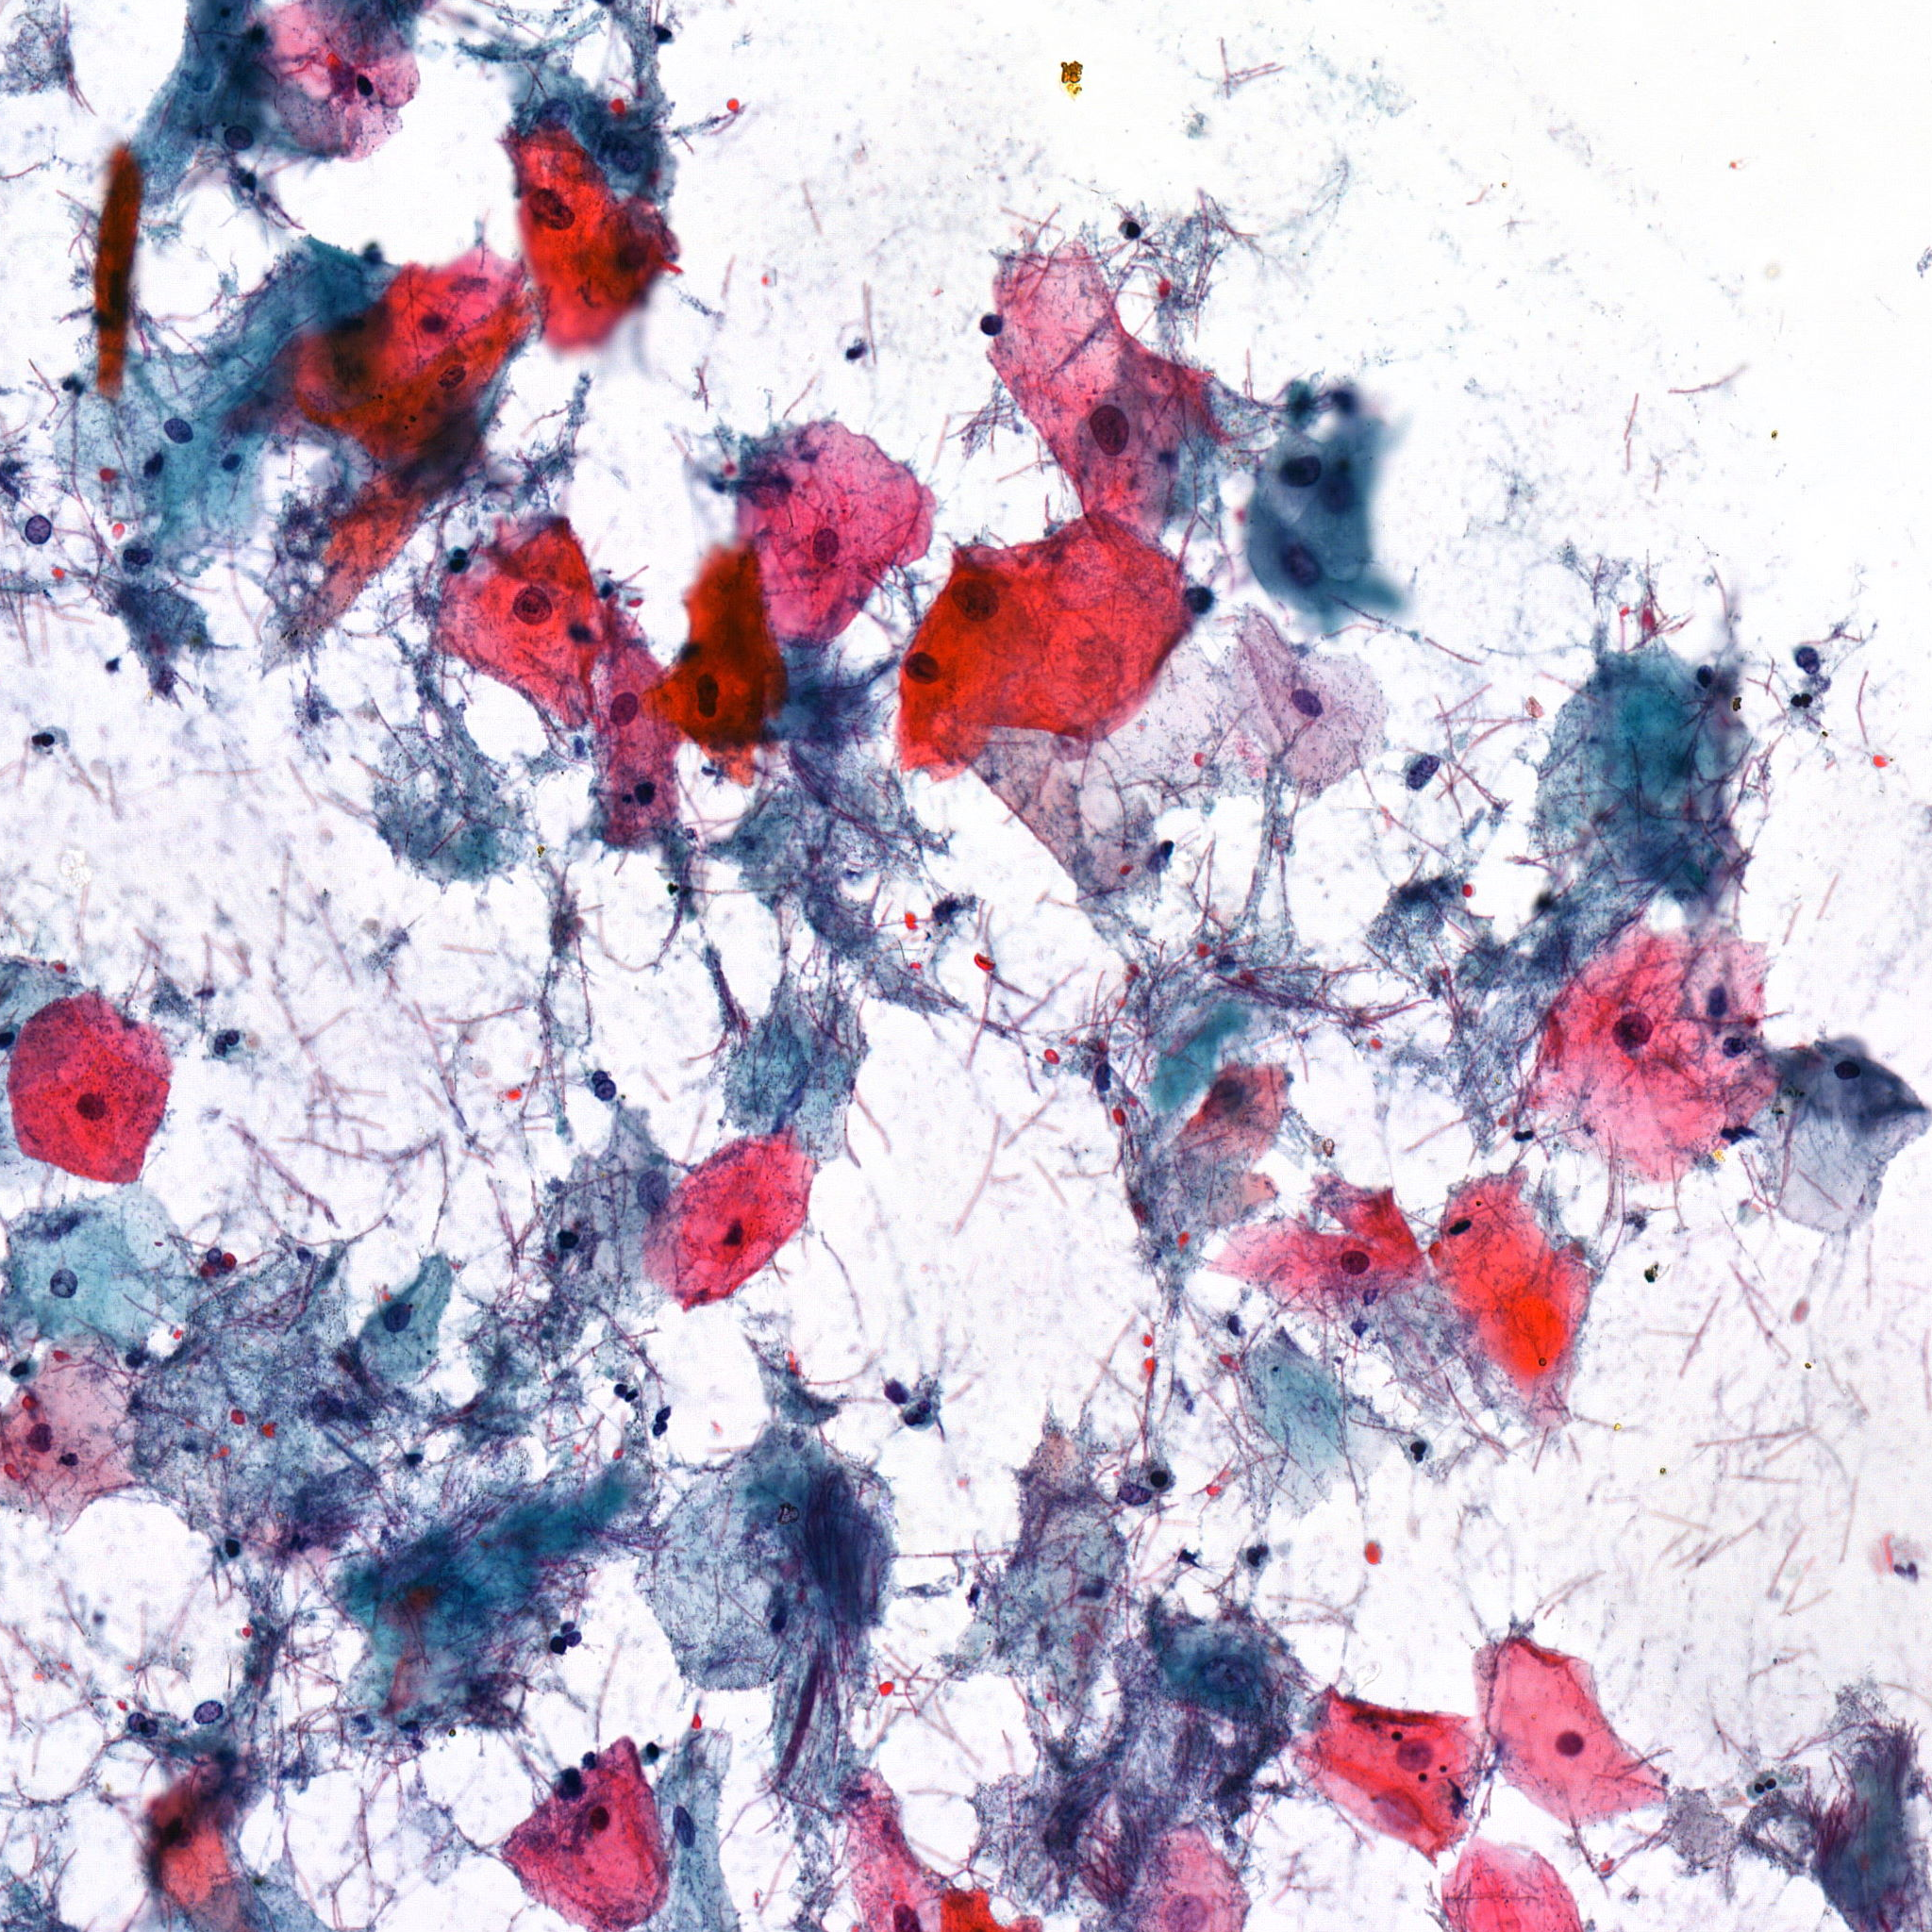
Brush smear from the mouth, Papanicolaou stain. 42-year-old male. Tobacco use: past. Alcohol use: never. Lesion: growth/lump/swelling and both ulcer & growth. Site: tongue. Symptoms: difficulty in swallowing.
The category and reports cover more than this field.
Cytological category of the sample: IV of IV, malignant cells.
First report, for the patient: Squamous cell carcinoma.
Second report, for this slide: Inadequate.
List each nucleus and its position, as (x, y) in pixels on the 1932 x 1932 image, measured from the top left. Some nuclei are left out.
Nuclei: (341, 84); (554, 116); (238, 138); (625, 155); (553, 208); (632, 258); (1108, 429); (179, 430); (1301, 473); (37, 530); (824, 545); (1301, 566); (974, 599); (533, 605); (921, 667); (708, 696); (1307, 703); (625, 709); (1633, 1032); (1848, 1070); (1223, 1100); (90, 1106); (653, 1193); (1356, 1263); (65, 1283); (398, 1318); (39, 1438); (1230, 1675); (1570, 1743); (1416, 1754); (1402, 1810); (600, 1819); (684, 1827); (1187, 1912); (908, 1919)